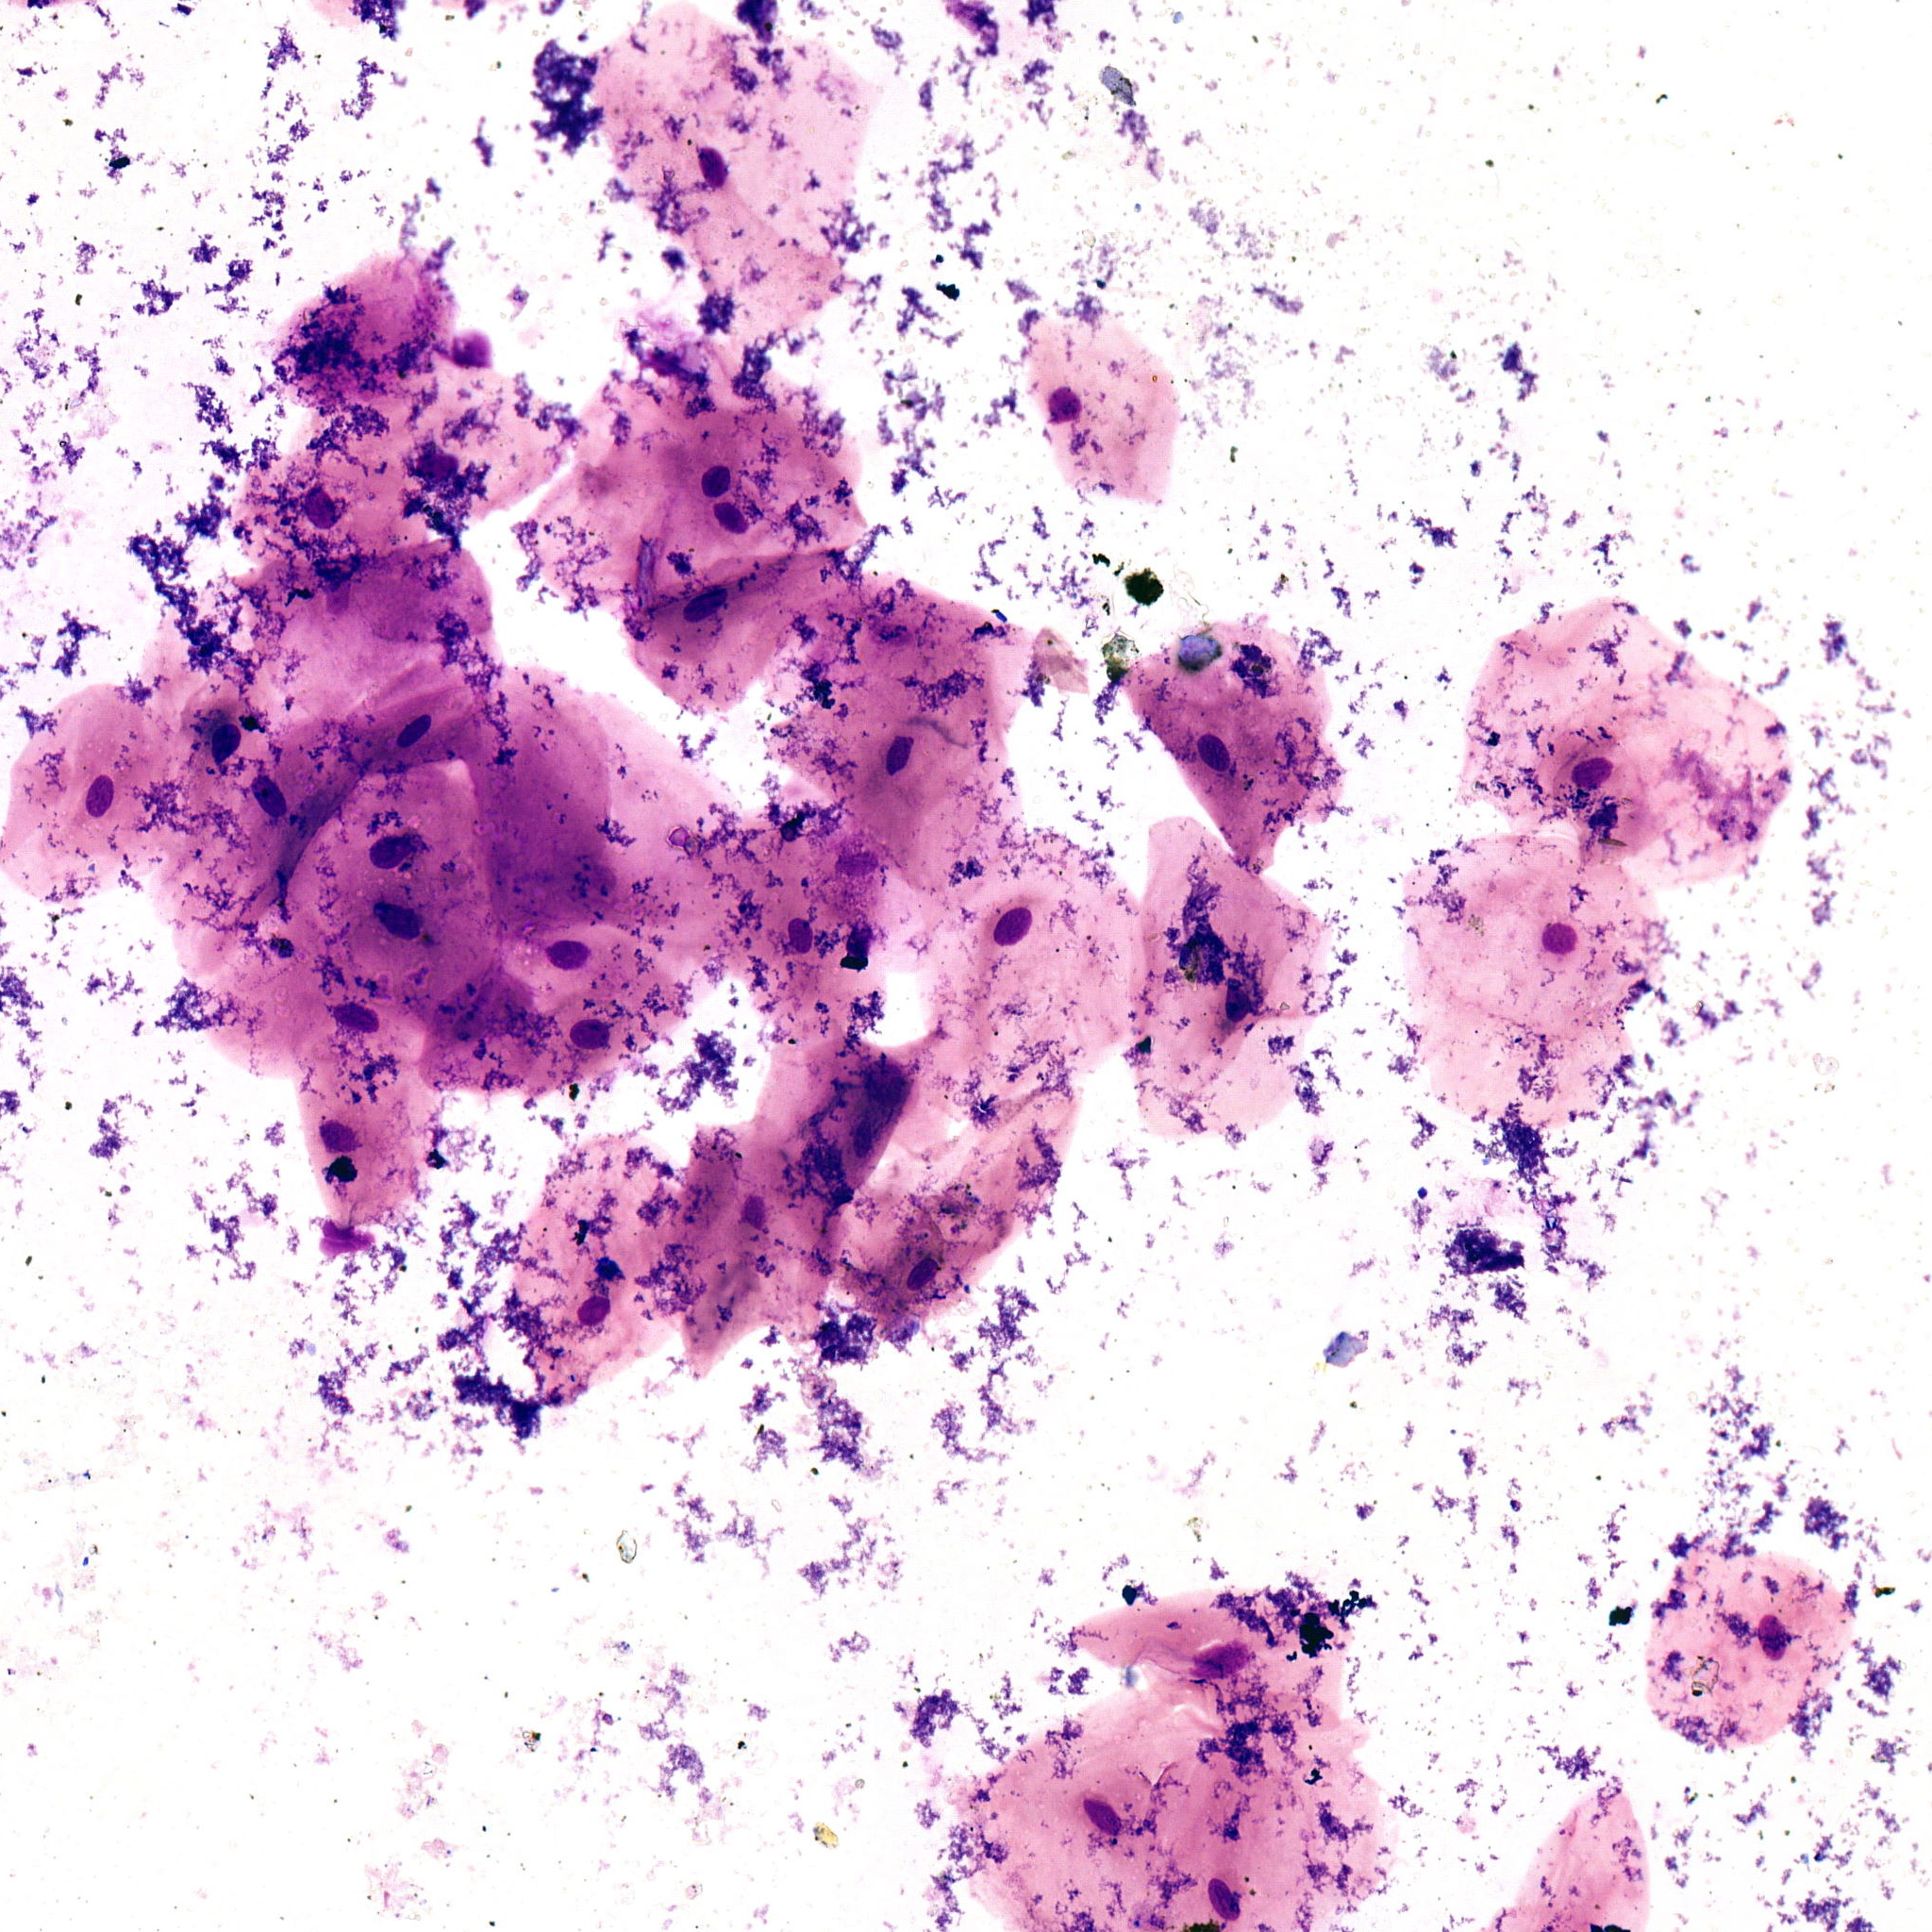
Oral brush cytology, MGG stain.
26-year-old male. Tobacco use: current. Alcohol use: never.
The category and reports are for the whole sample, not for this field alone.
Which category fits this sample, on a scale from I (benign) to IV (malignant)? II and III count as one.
Category I: normal or benign squamous epithelial cells, no cytological atypia.
Patient's initial cytology report: Normal.
Review of this slide: NILM.
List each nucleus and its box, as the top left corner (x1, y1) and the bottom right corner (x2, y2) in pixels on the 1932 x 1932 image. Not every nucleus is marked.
Nuclei: x1=697, y1=146, x2=728, y2=189; x1=1047, y1=386, x2=1081, y2=424; x1=701, y1=465, x2=730, y2=498; x1=302, y1=485, x2=342, y2=528; x1=713, y1=501, x2=748, y2=533; x1=683, y1=586, x2=727, y2=623; x1=396, y1=714, x2=431, y2=747; x1=209, y1=719, x2=241, y2=764; x1=1197, y1=734, x2=1231, y2=773; x1=885, y1=735, x2=913, y2=774; x1=1571, y1=757, x2=1612, y2=791; x1=84, y1=774, x2=114, y2=817; x1=251, y1=774, x2=287, y2=820; x1=369, y1=832, x2=420, y2=869; x1=373, y1=901, x2=422, y2=940; x1=992, y1=906, x2=1032, y2=945; x1=788, y1=918, x2=812, y2=953; x1=1541, y1=922, x2=1577, y2=956; x1=546, y1=940, x2=590, y2=970; x1=1226, y1=990, x2=1250, y2=1021; x1=331, y1=1001, x2=378, y2=1033; x1=570, y1=1018, x2=610, y2=1050; x1=866, y1=1061, x2=903, y2=1107; x1=319, y1=1120, x2=358, y2=1154; x1=741, y1=1194, x2=766, y2=1230; x1=907, y1=1255, x2=940, y2=1291; x1=578, y1=1296, x2=610, y2=1324; x1=1759, y1=1616, x2=1786, y2=1657; x1=1195, y1=1642, x2=1249, y2=1677; x1=1082, y1=1796, x2=1122, y2=1839; x1=1209, y1=1880, x2=1240, y2=1920